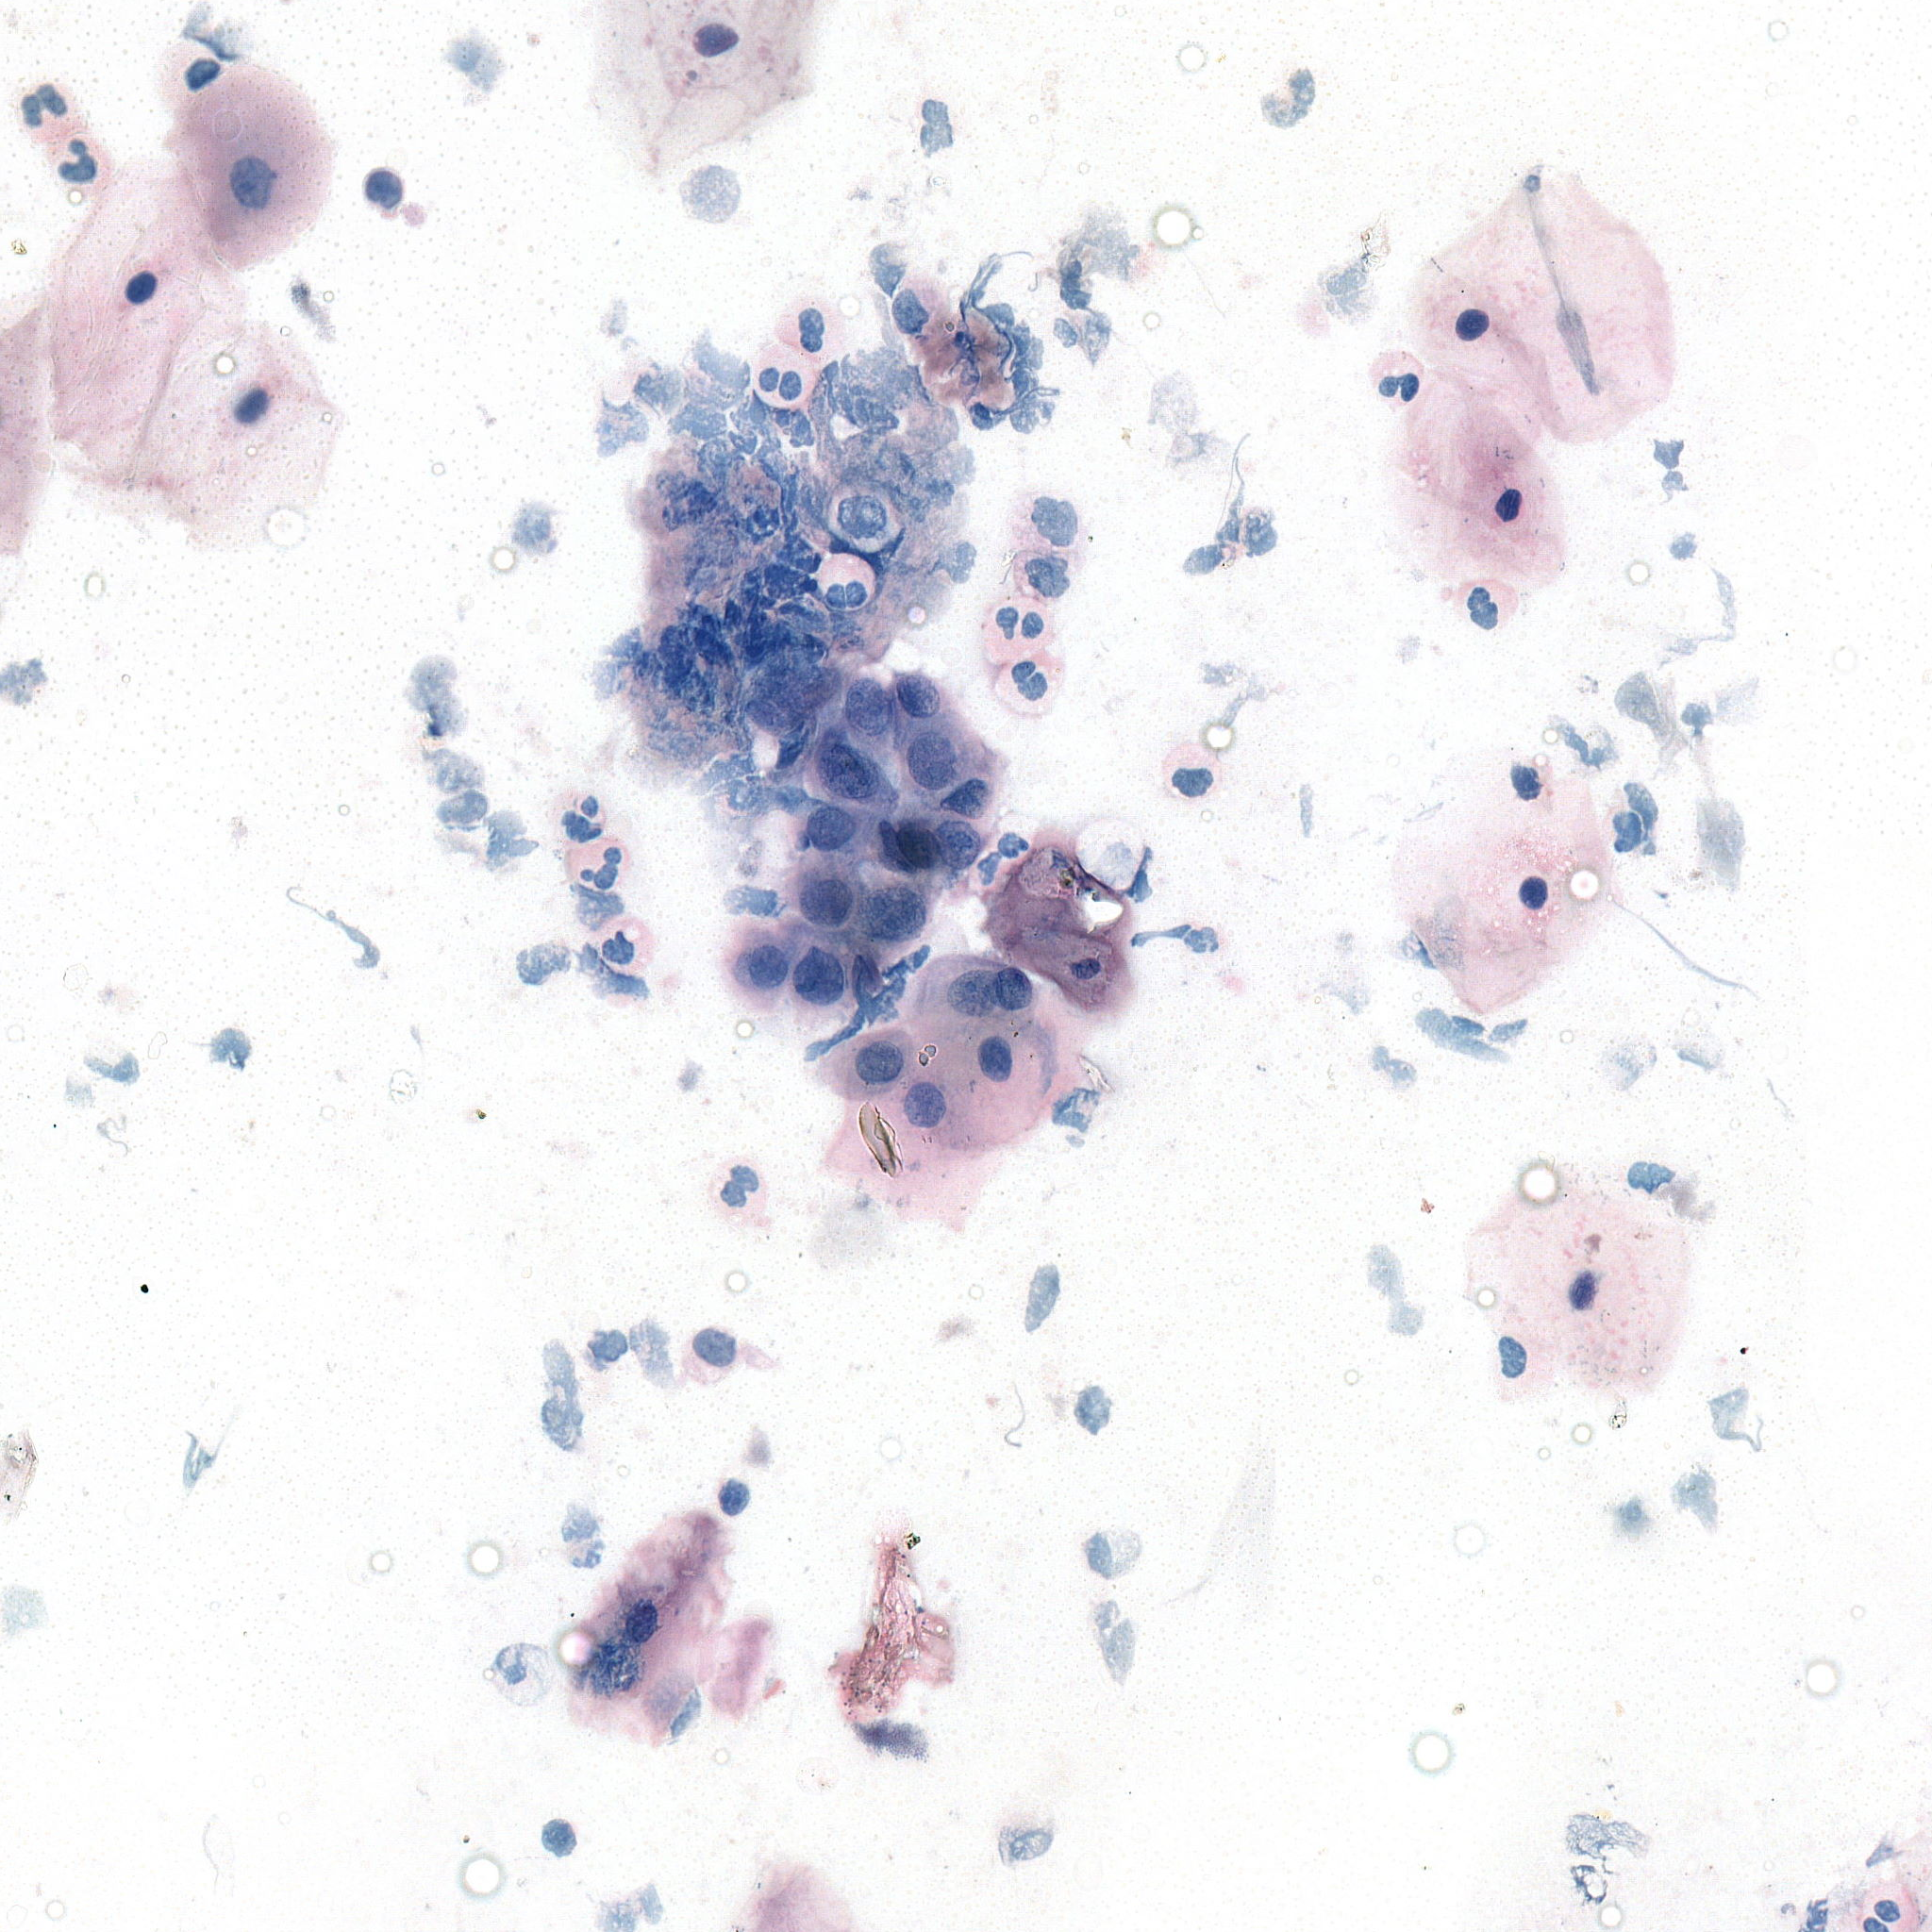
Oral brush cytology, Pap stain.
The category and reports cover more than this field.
The sample was graded category II or III on a scale from I to IV: changes from mild to suspicious, short of a definite malignant diagnosis.
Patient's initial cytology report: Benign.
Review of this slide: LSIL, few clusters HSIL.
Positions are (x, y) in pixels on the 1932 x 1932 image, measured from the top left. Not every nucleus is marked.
Nuclei: (715, 41); (253, 182); (140, 288); (1473, 325); (250, 405); (1508, 506); (917, 695); (869, 707); (932, 760); (848, 770); (965, 798); (830, 828); (958, 846); (1533, 892); (826, 902); (893, 914); (769, 968); (818, 975); (867, 979); (1013, 989); (971, 993); (995, 1058); (879, 1062); (924, 1104); (1583, 1291); (641, 1621)